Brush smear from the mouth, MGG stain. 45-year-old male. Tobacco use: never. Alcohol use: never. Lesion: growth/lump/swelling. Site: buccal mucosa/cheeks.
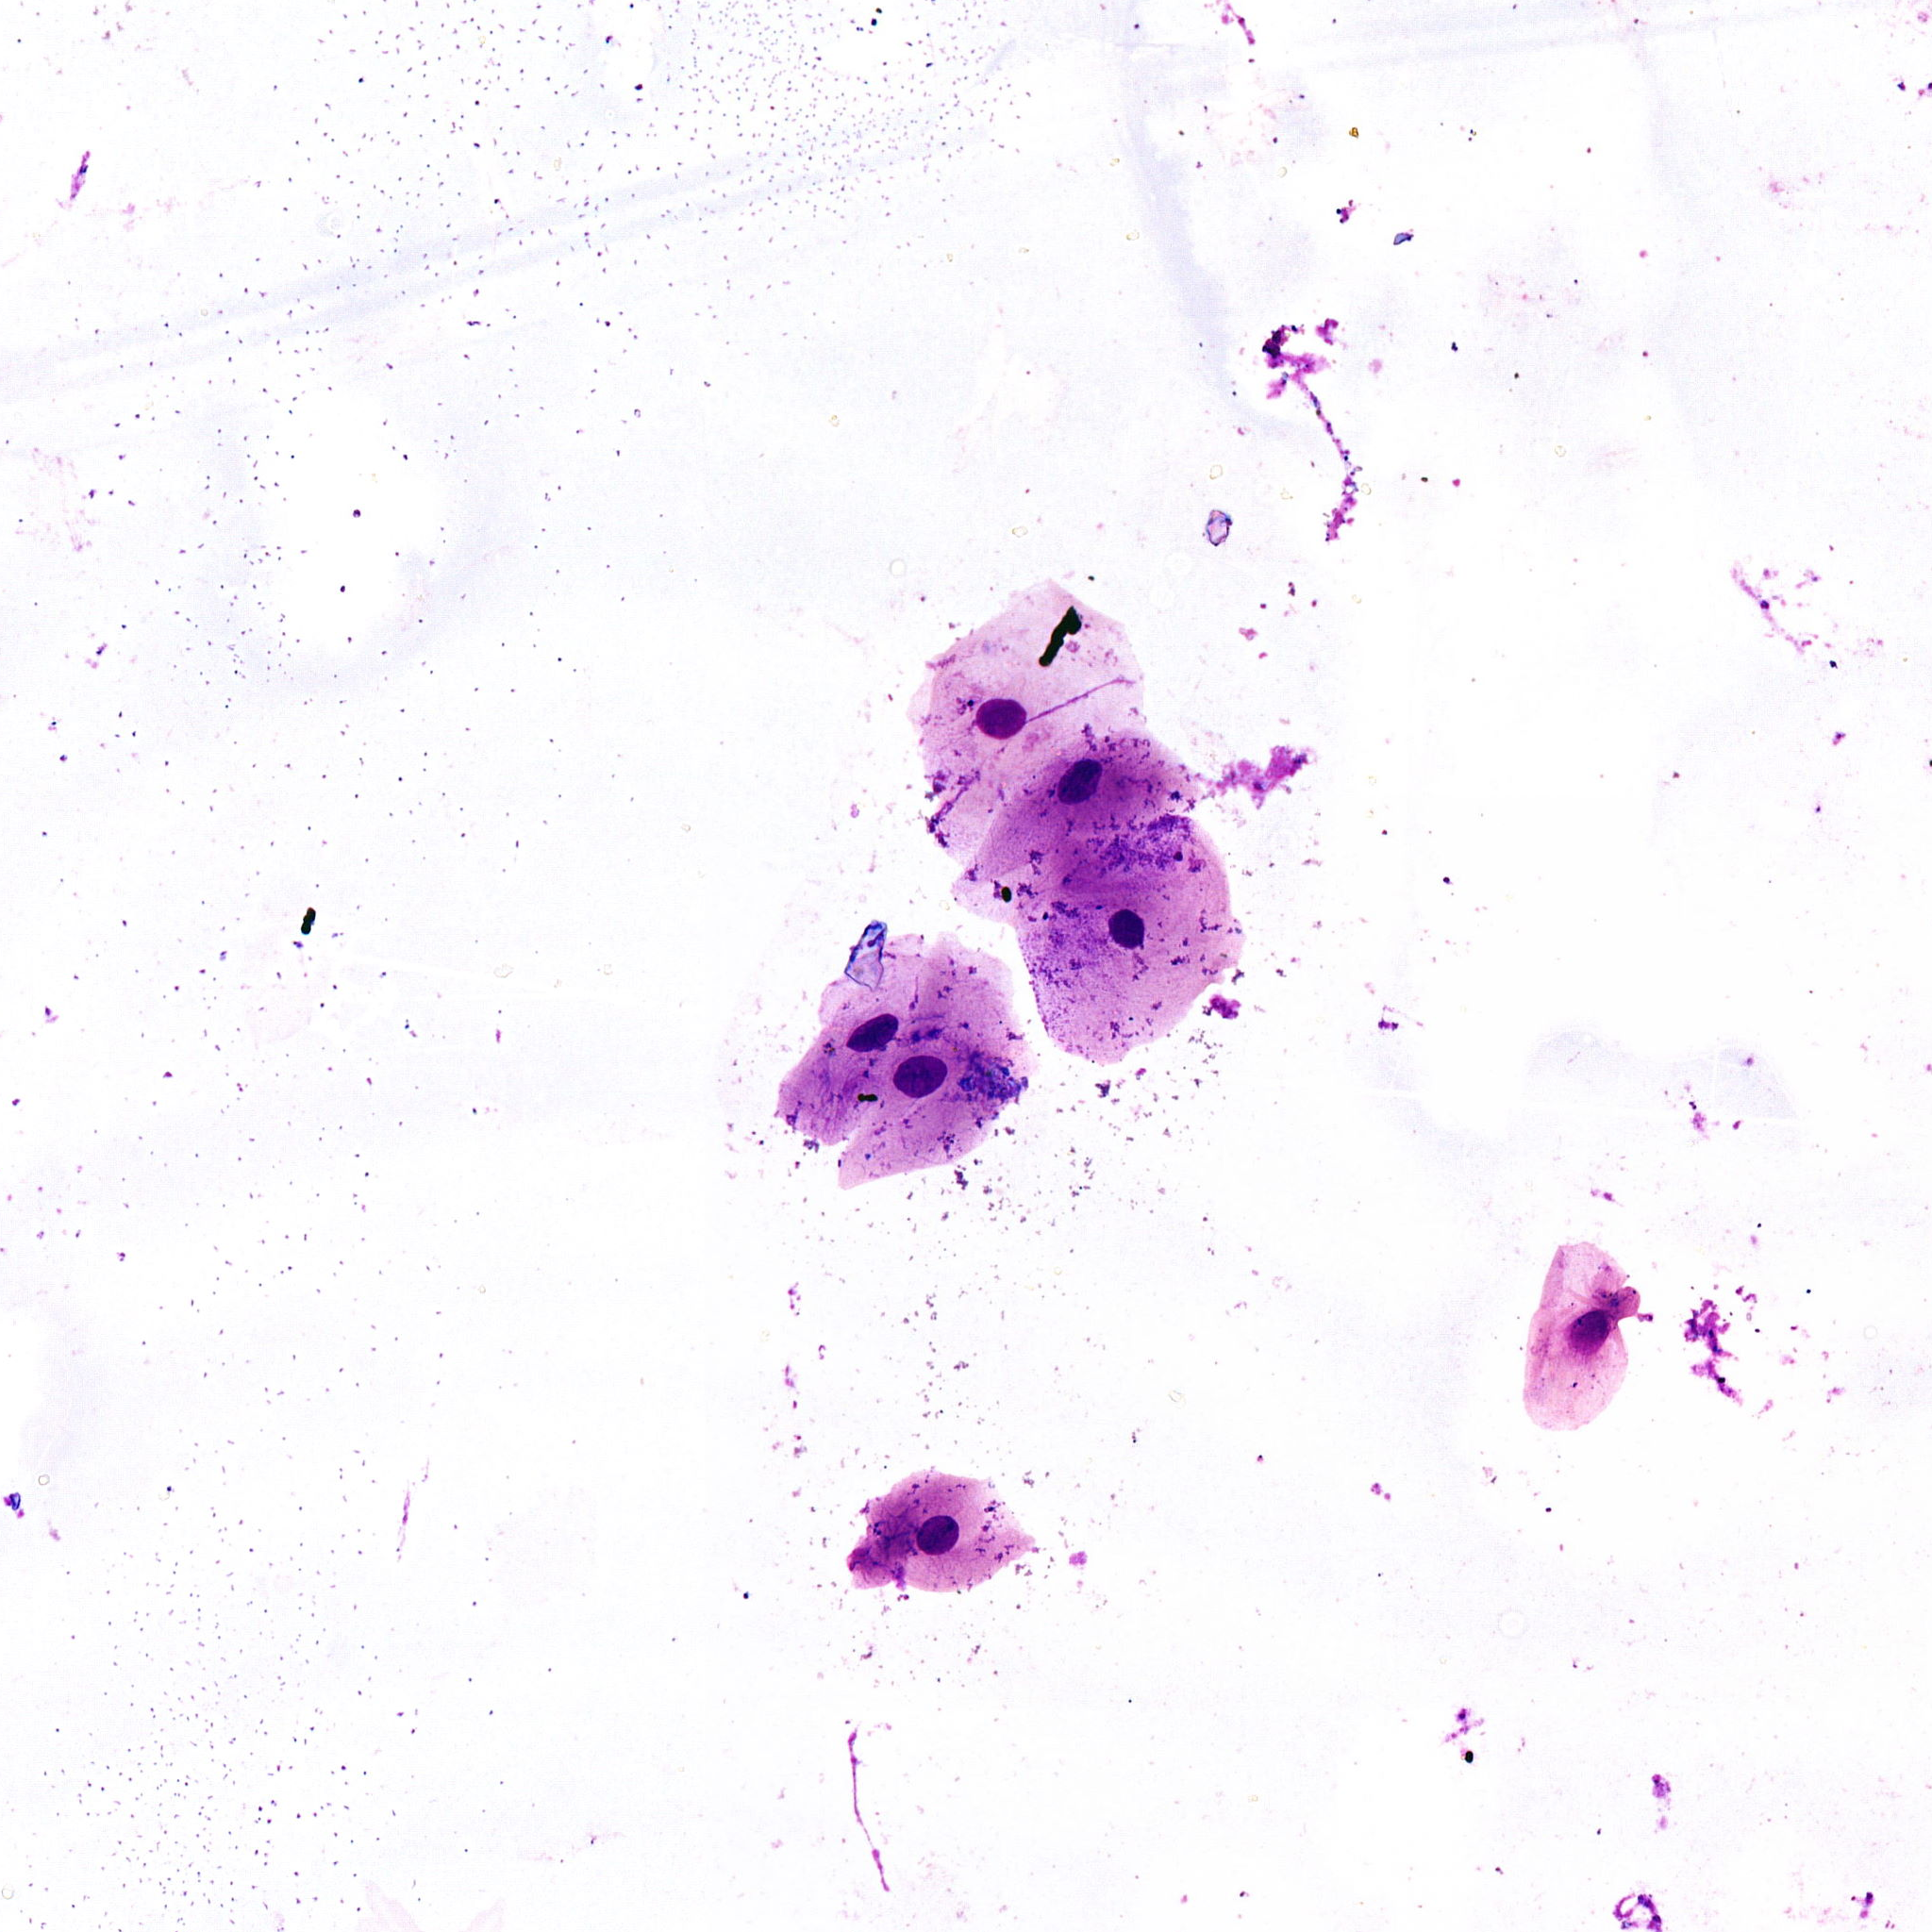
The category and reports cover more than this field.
The sample was graded category I on a scale from I to IV: normal or benign squamous epithelial cells, no cytological atypia.
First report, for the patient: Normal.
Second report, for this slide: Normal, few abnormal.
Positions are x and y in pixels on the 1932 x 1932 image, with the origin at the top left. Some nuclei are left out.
Nuclei: x=999, y=718; x=1080, y=781; x=1125, y=928; x=872, y=1033; x=919, y=1076; x=1588, y=1331; x=937, y=1534